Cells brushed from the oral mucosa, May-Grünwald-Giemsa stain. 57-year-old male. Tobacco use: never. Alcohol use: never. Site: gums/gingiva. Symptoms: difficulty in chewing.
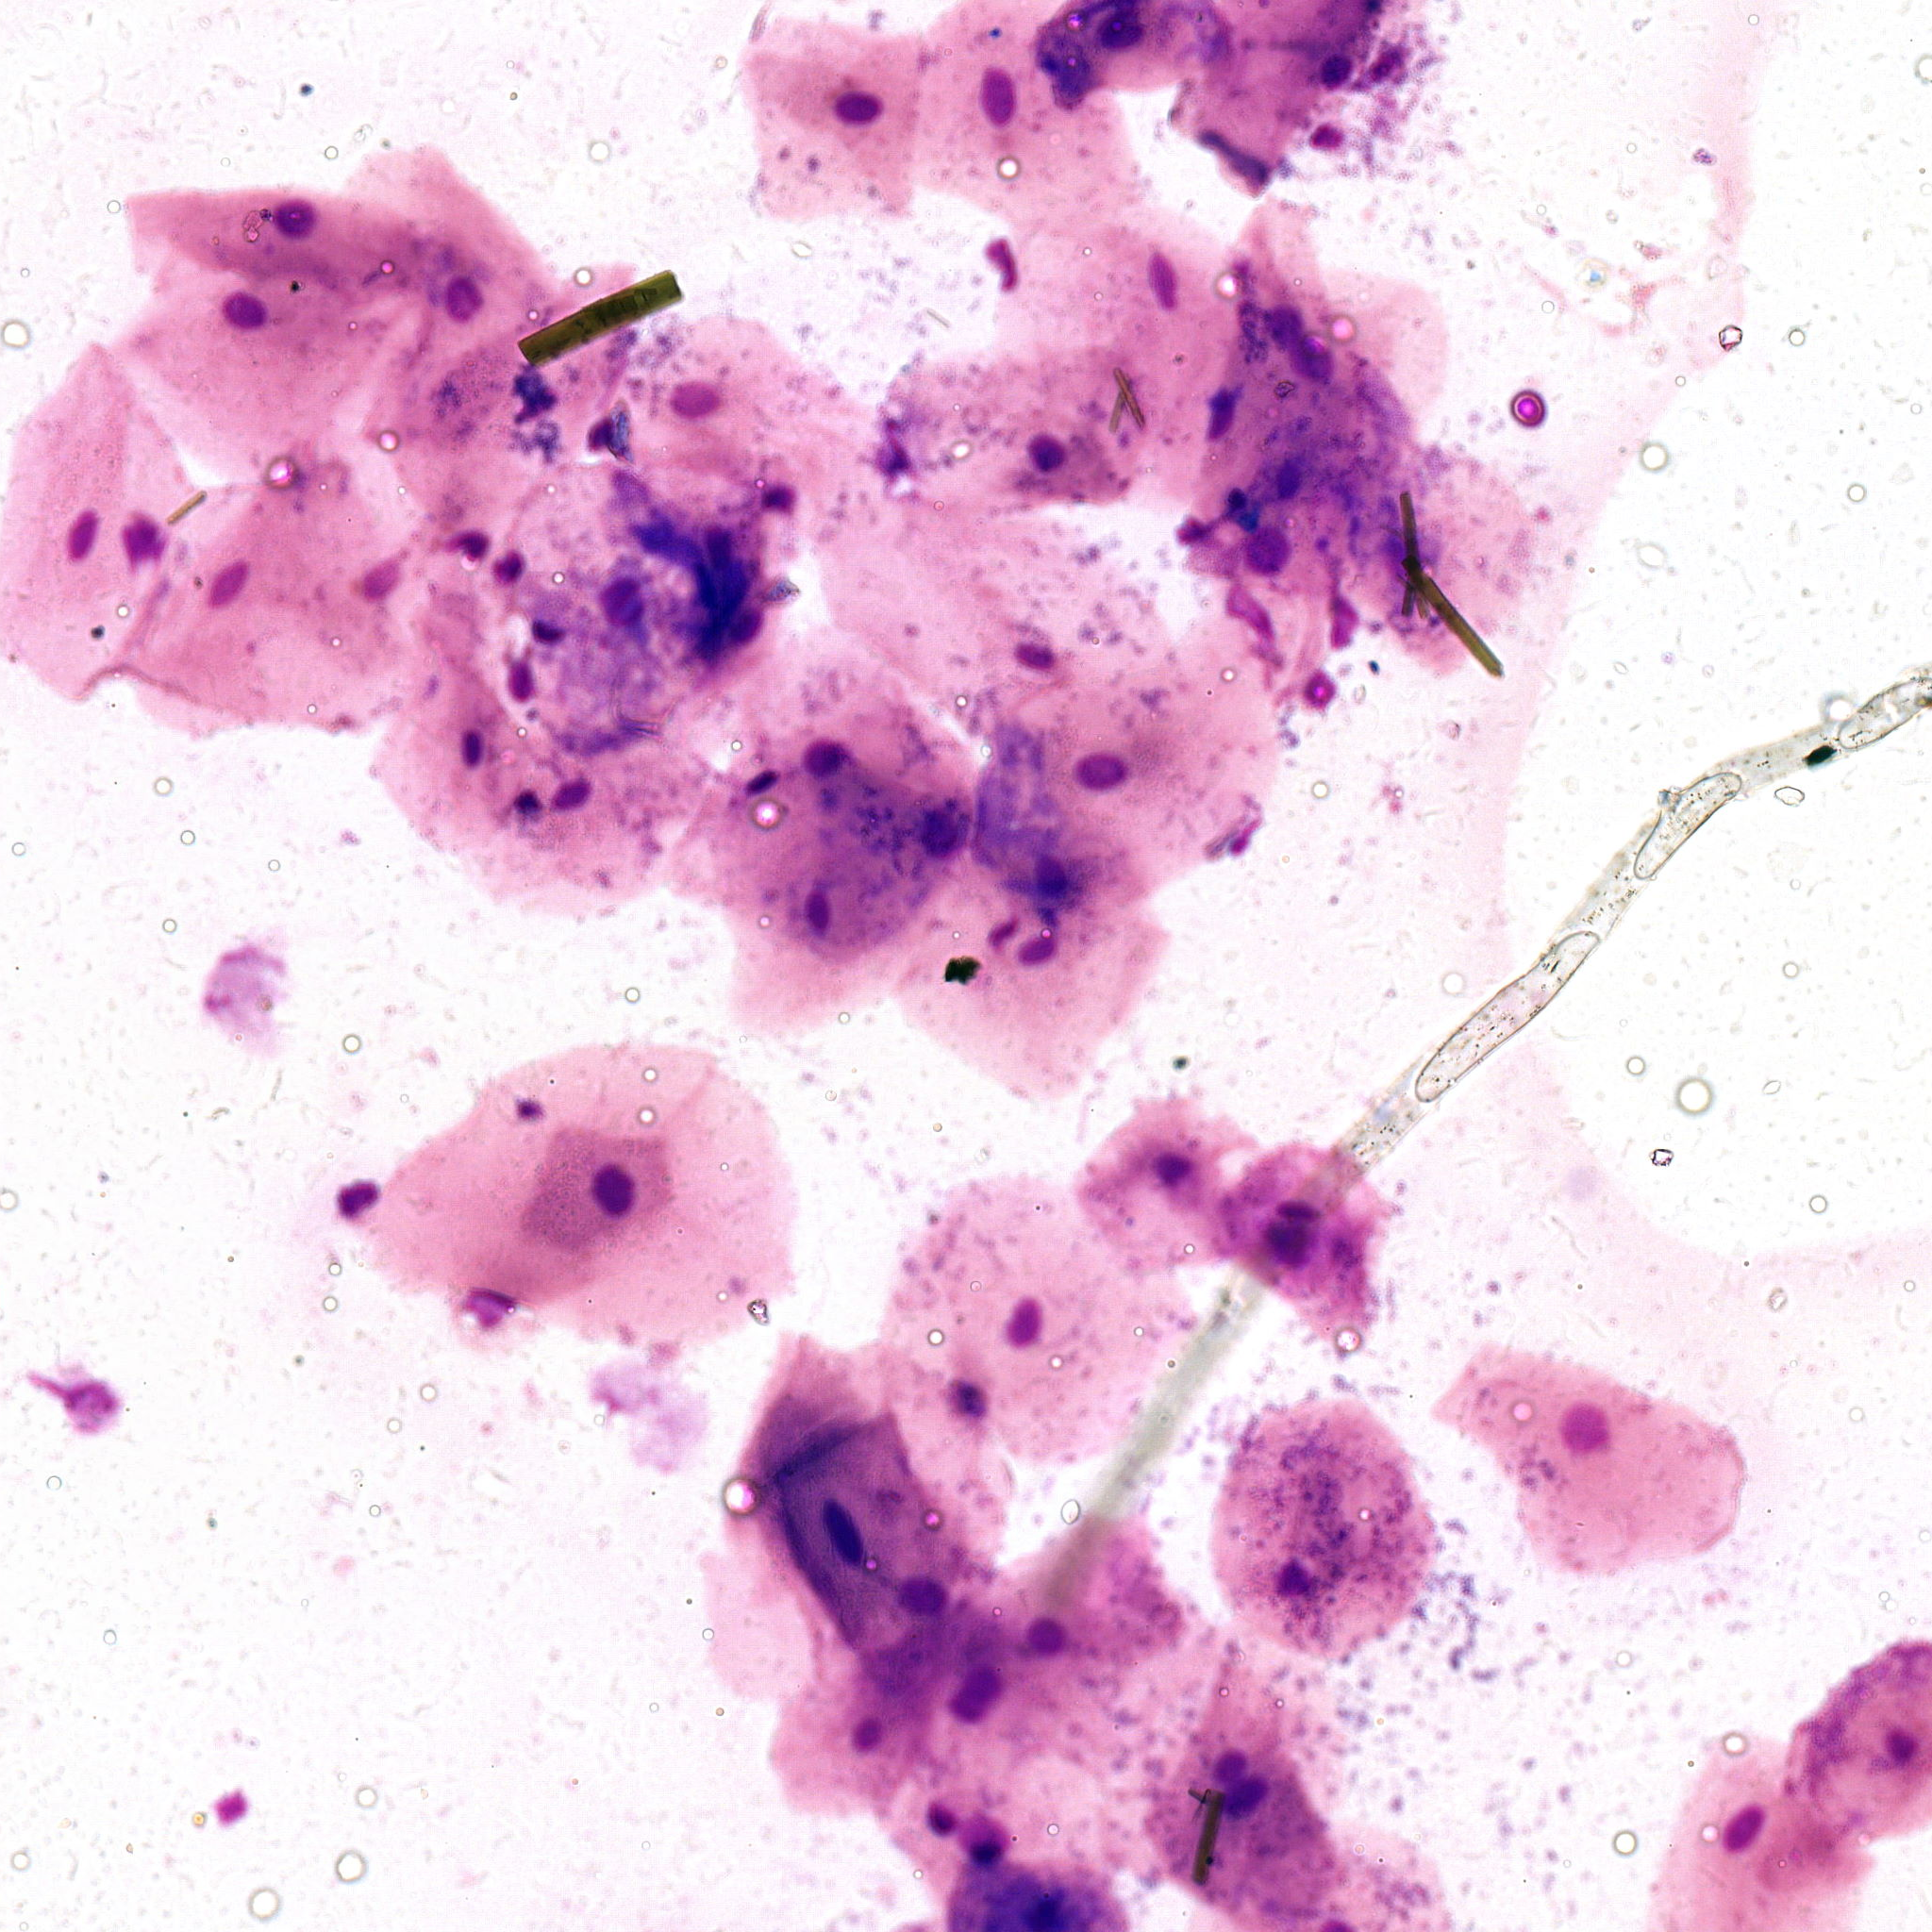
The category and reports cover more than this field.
The sample was graded category I on a scale from I to IV: normal or benign squamous epithelial cells, no cytological atypia.
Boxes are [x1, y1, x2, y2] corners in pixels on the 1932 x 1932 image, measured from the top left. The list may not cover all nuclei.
Nuclei: [978, 66, 1015, 125]; [832, 91, 882, 124]; [274, 200, 316, 237]; [1146, 247, 1177, 309]; [444, 276, 482, 320]; [222, 291, 267, 327]; [670, 380, 720, 418]; [1030, 434, 1064, 471]; [66, 508, 98, 561]; [1244, 525, 1288, 575]; [363, 557, 400, 600]; [208, 559, 248, 607]; [598, 577, 642, 625]; [1014, 641, 1055, 671]; [508, 659, 533, 700]; [801, 739, 846, 778]; [1074, 753, 1127, 790]; [552, 777, 590, 809]; [920, 808, 958, 858]; [804, 889, 829, 935]; [1017, 938, 1057, 965]; [1151, 1149, 1191, 1186]; [591, 1164, 634, 1215]; [1267, 1223, 1309, 1263]; [1005, 1297, 1041, 1346]; [1560, 1403, 1609, 1454]; [1275, 1557, 1313, 1597]; [898, 1576, 944, 1613]; [1025, 1618, 1065, 1654]; [948, 1664, 1001, 1723]; [1886, 1726, 1918, 1765]; [1220, 1775, 1267, 1818]; [1723, 1805, 1764, 1851]
Patient's initial cytology report: Normal.
Review of this slide: Inflammation.